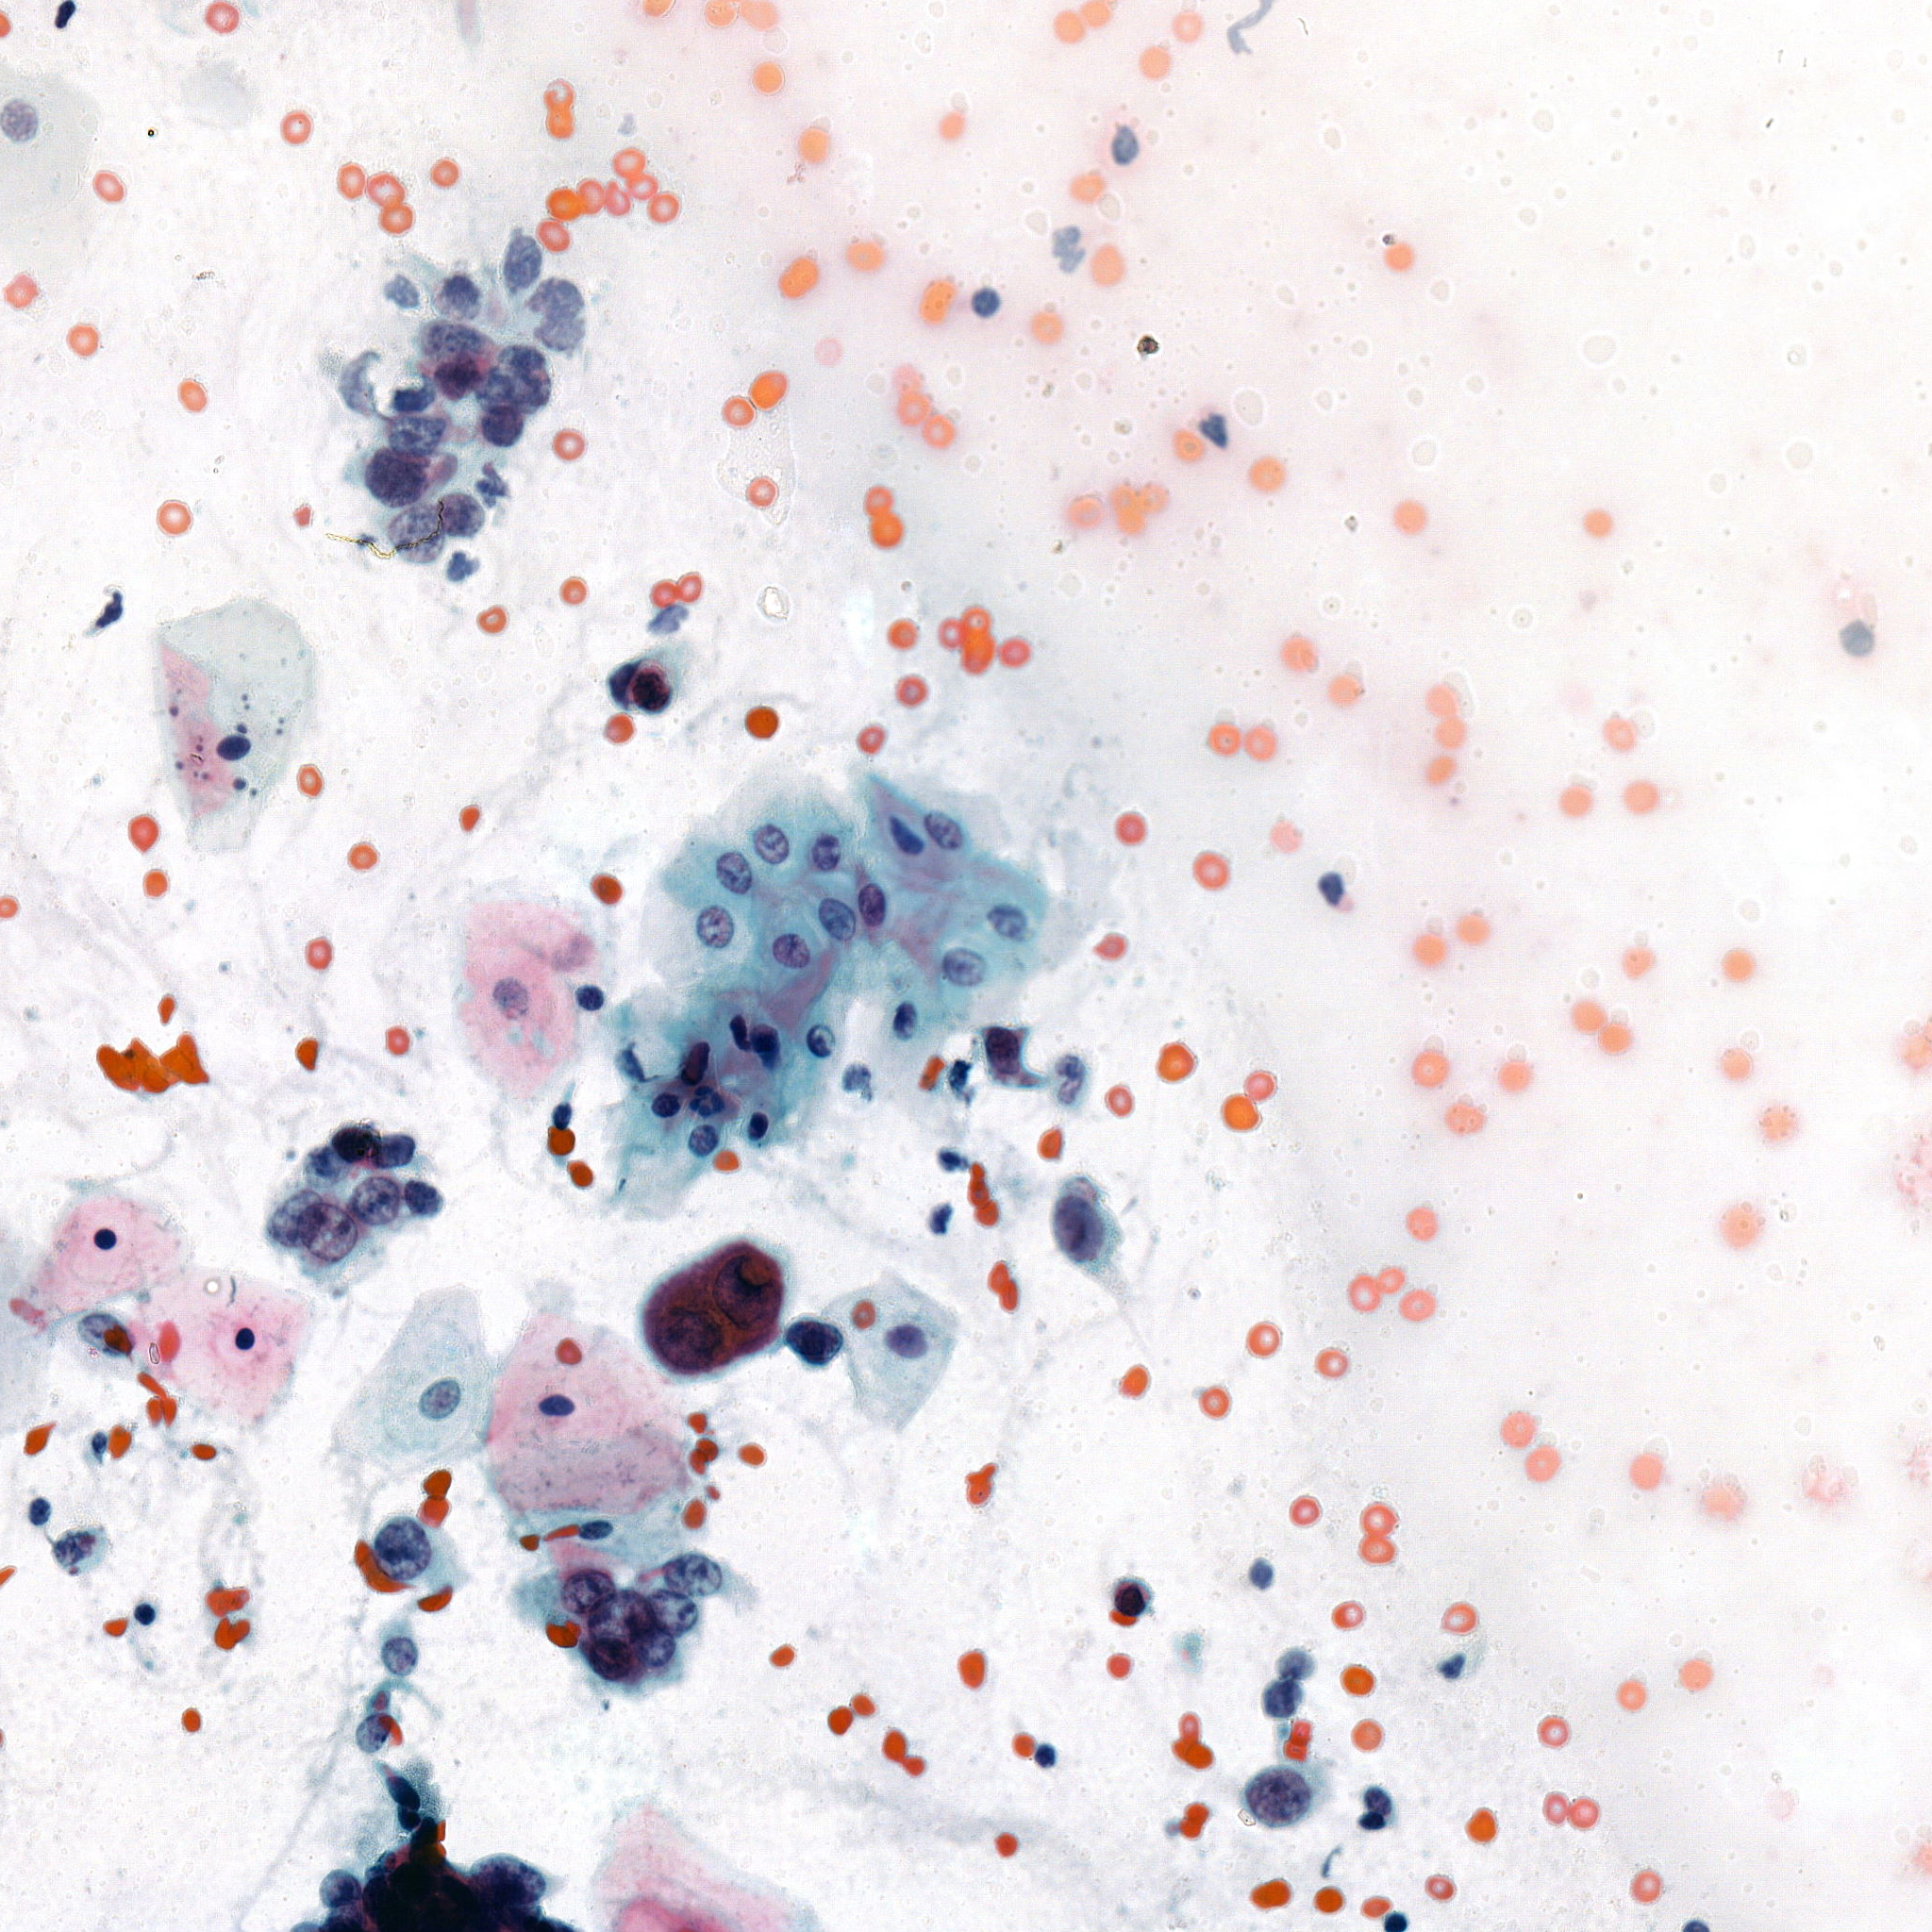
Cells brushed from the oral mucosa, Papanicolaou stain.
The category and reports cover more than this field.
Sample category II or III (scale I to IV): mild changes up to atypical or suspicious cells, not definitely malignant.
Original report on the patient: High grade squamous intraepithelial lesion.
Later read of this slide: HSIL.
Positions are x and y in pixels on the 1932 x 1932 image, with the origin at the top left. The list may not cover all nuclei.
Nuclei: x=458, y=300; x=457, y=341; x=459, y=382; x=510, y=395; x=502, y=432; x=415, y=435; x=396, y=479; x=464, y=516; x=233, y=747; x=944, y=832; x=907, y=835; x=772, y=844; x=825, y=853; x=734, y=873; x=872, y=906; x=838, y=919; x=1008, y=923; x=716, y=928; x=791, y=951; x=966, y=966; x=510, y=998; x=906, y=1022; x=820, y=1042; x=765, y=1047; x=666, y=1105; x=704, y=1139; x=1077, y=1228; x=908, y=1340; x=810, y=1342; x=441, y=1399; x=556, y=1406; x=596, y=1530; x=402, y=1550; x=693, y=1574; x=587, y=1591; x=672, y=1612; x=621, y=1616; x=657, y=1648; x=400, y=1658; x=612, y=1660; x=372, y=1734; x=1278, y=1797; x=339, y=1888